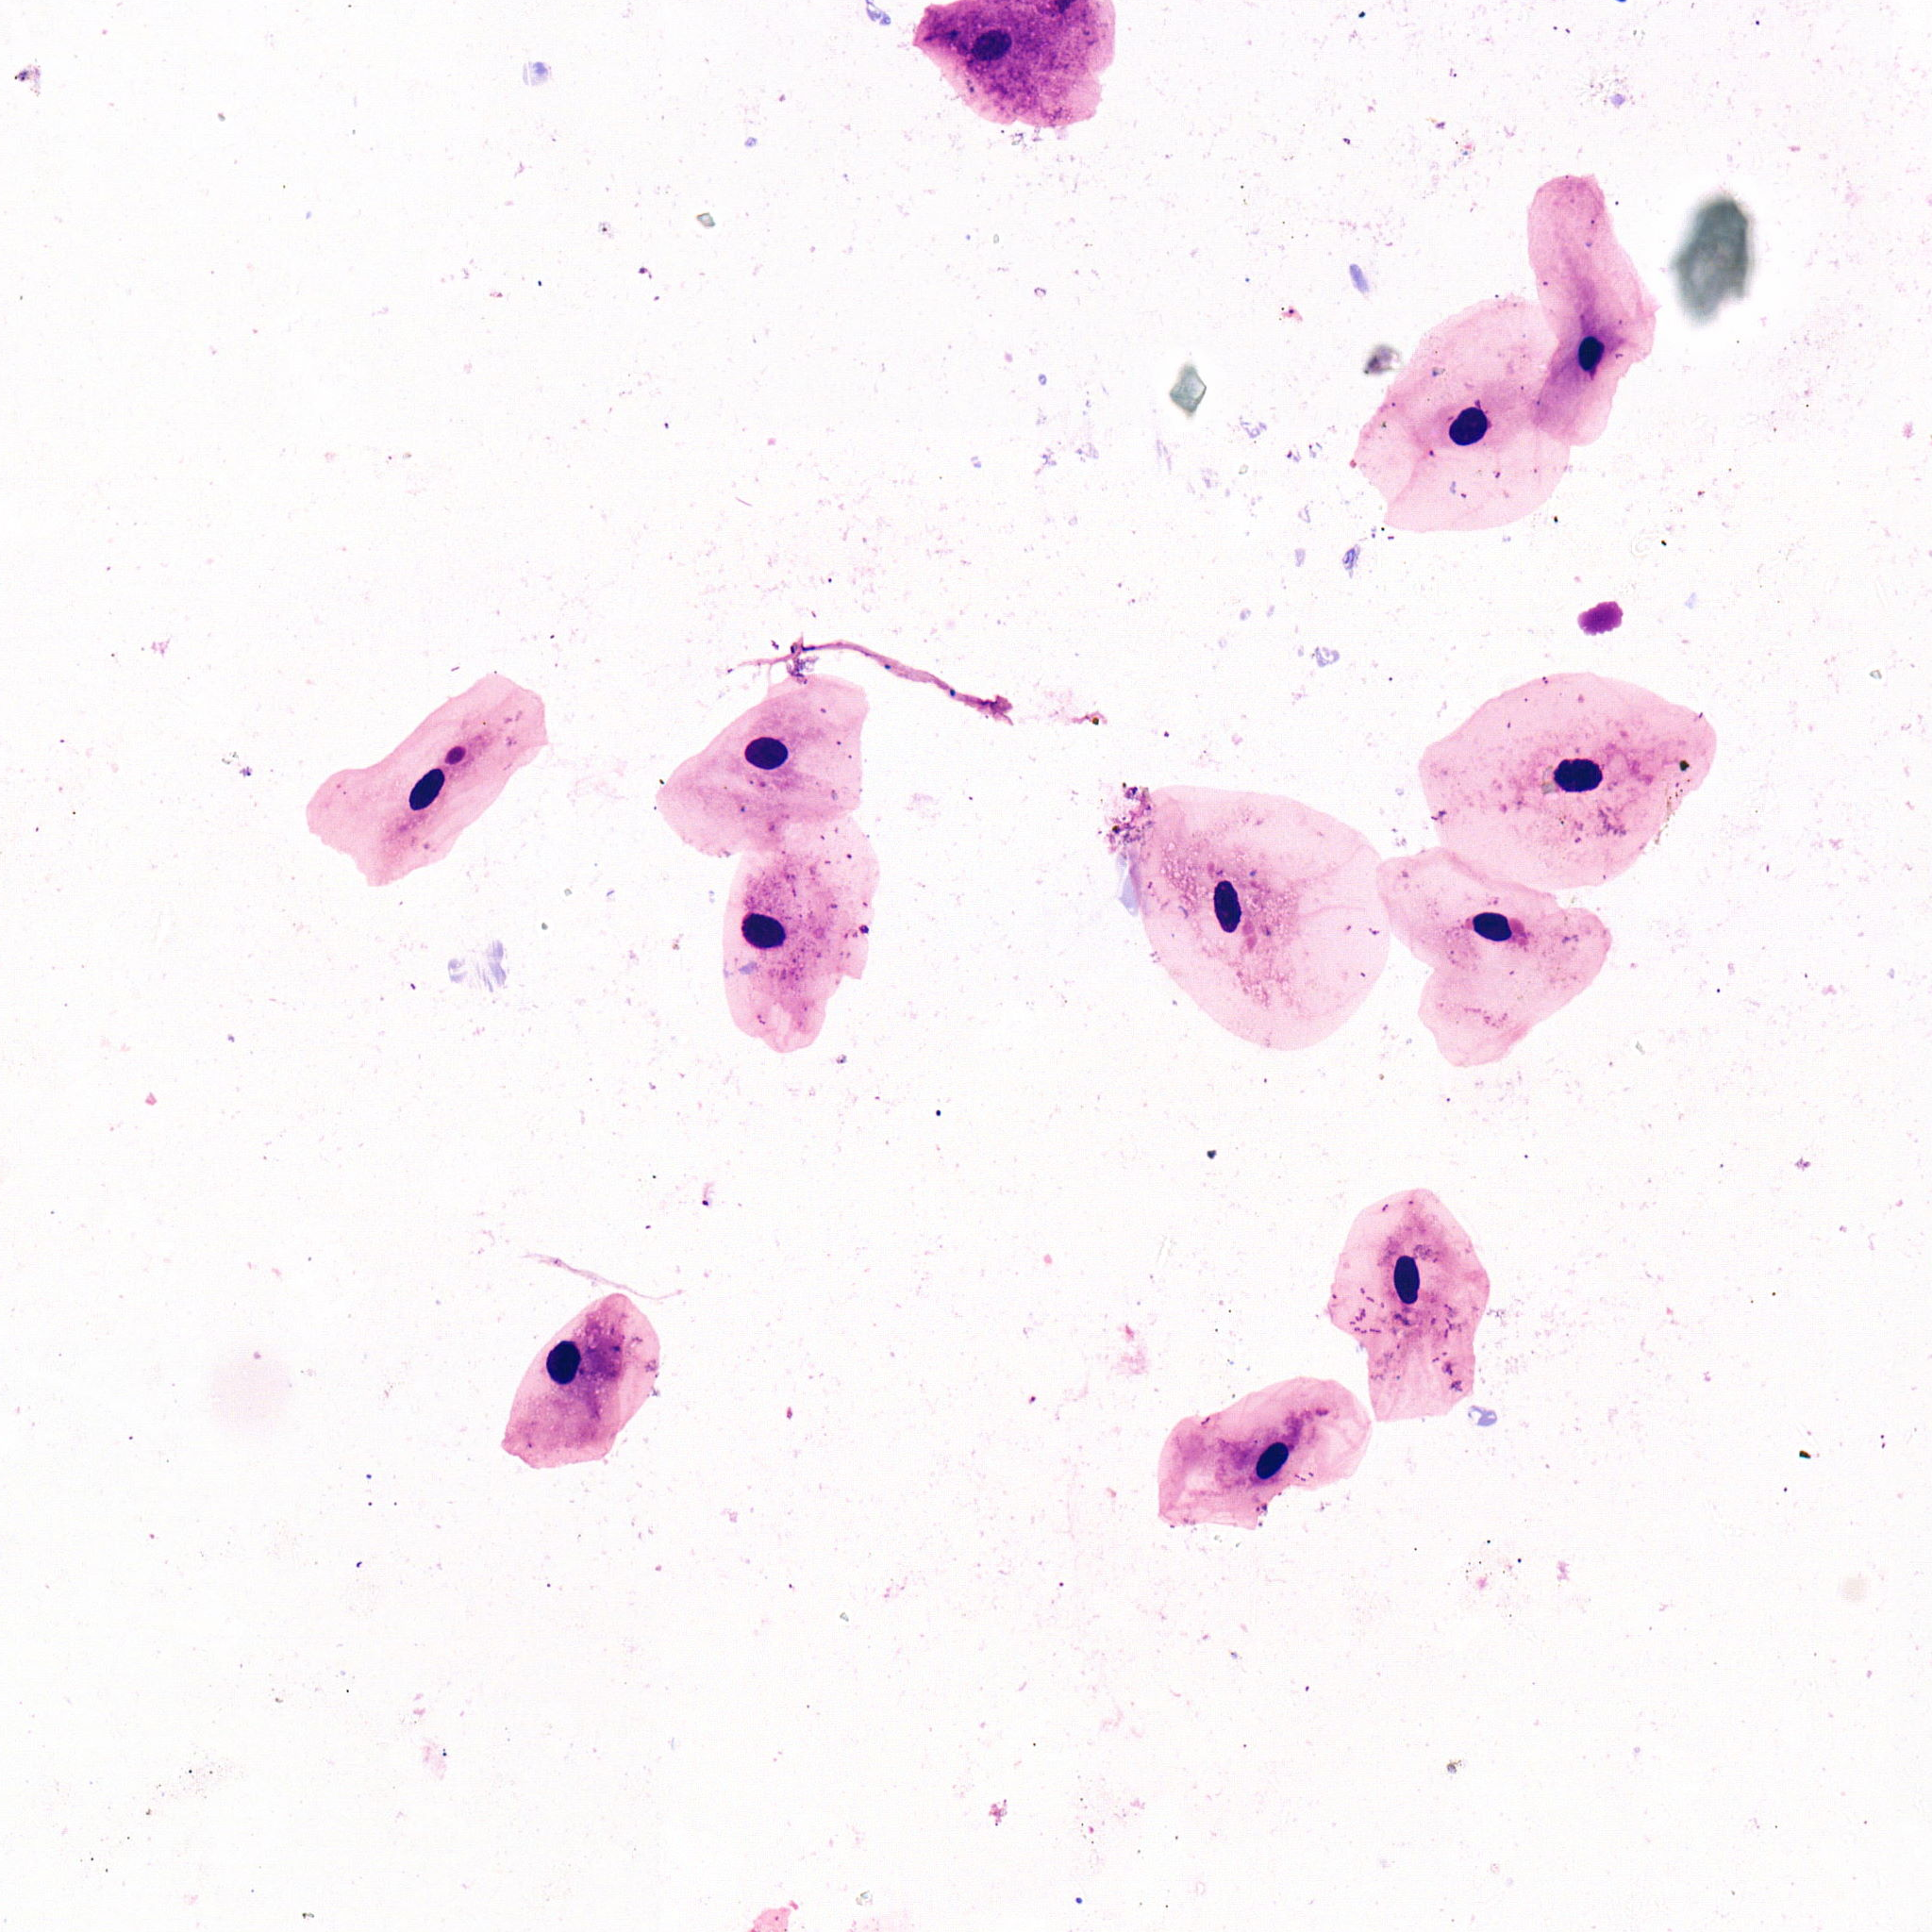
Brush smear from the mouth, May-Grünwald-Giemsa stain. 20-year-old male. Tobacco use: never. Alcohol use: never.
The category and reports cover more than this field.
The sample was graded category I on a scale from I to IV: normal or benign squamous epithelial cells, no cytological atypia.
Patient's initial cytology report: Normal.
Review of this slide: Normal.
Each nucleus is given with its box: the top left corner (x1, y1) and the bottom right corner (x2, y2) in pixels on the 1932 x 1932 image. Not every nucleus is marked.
Nuclei: x1=973, y1=28, x2=1010, y2=61; x1=1578, y1=335, x2=1604, y2=373; x1=1449, y1=405, x2=1489, y2=446; x1=745, y1=736, x2=789, y2=771; x1=1554, y1=758, x2=1603, y2=793; x1=408, y1=768, x2=445, y2=811; x1=1212, y1=880, x2=1241, y2=934; x1=1470, y1=910, x2=1513, y2=942; x1=741, y1=912, x2=786, y2=950; x1=1392, y1=1255, x2=1421, y2=1305; x1=546, y1=1341, x2=580, y2=1385; x1=1256, y1=1441, x2=1290, y2=1480